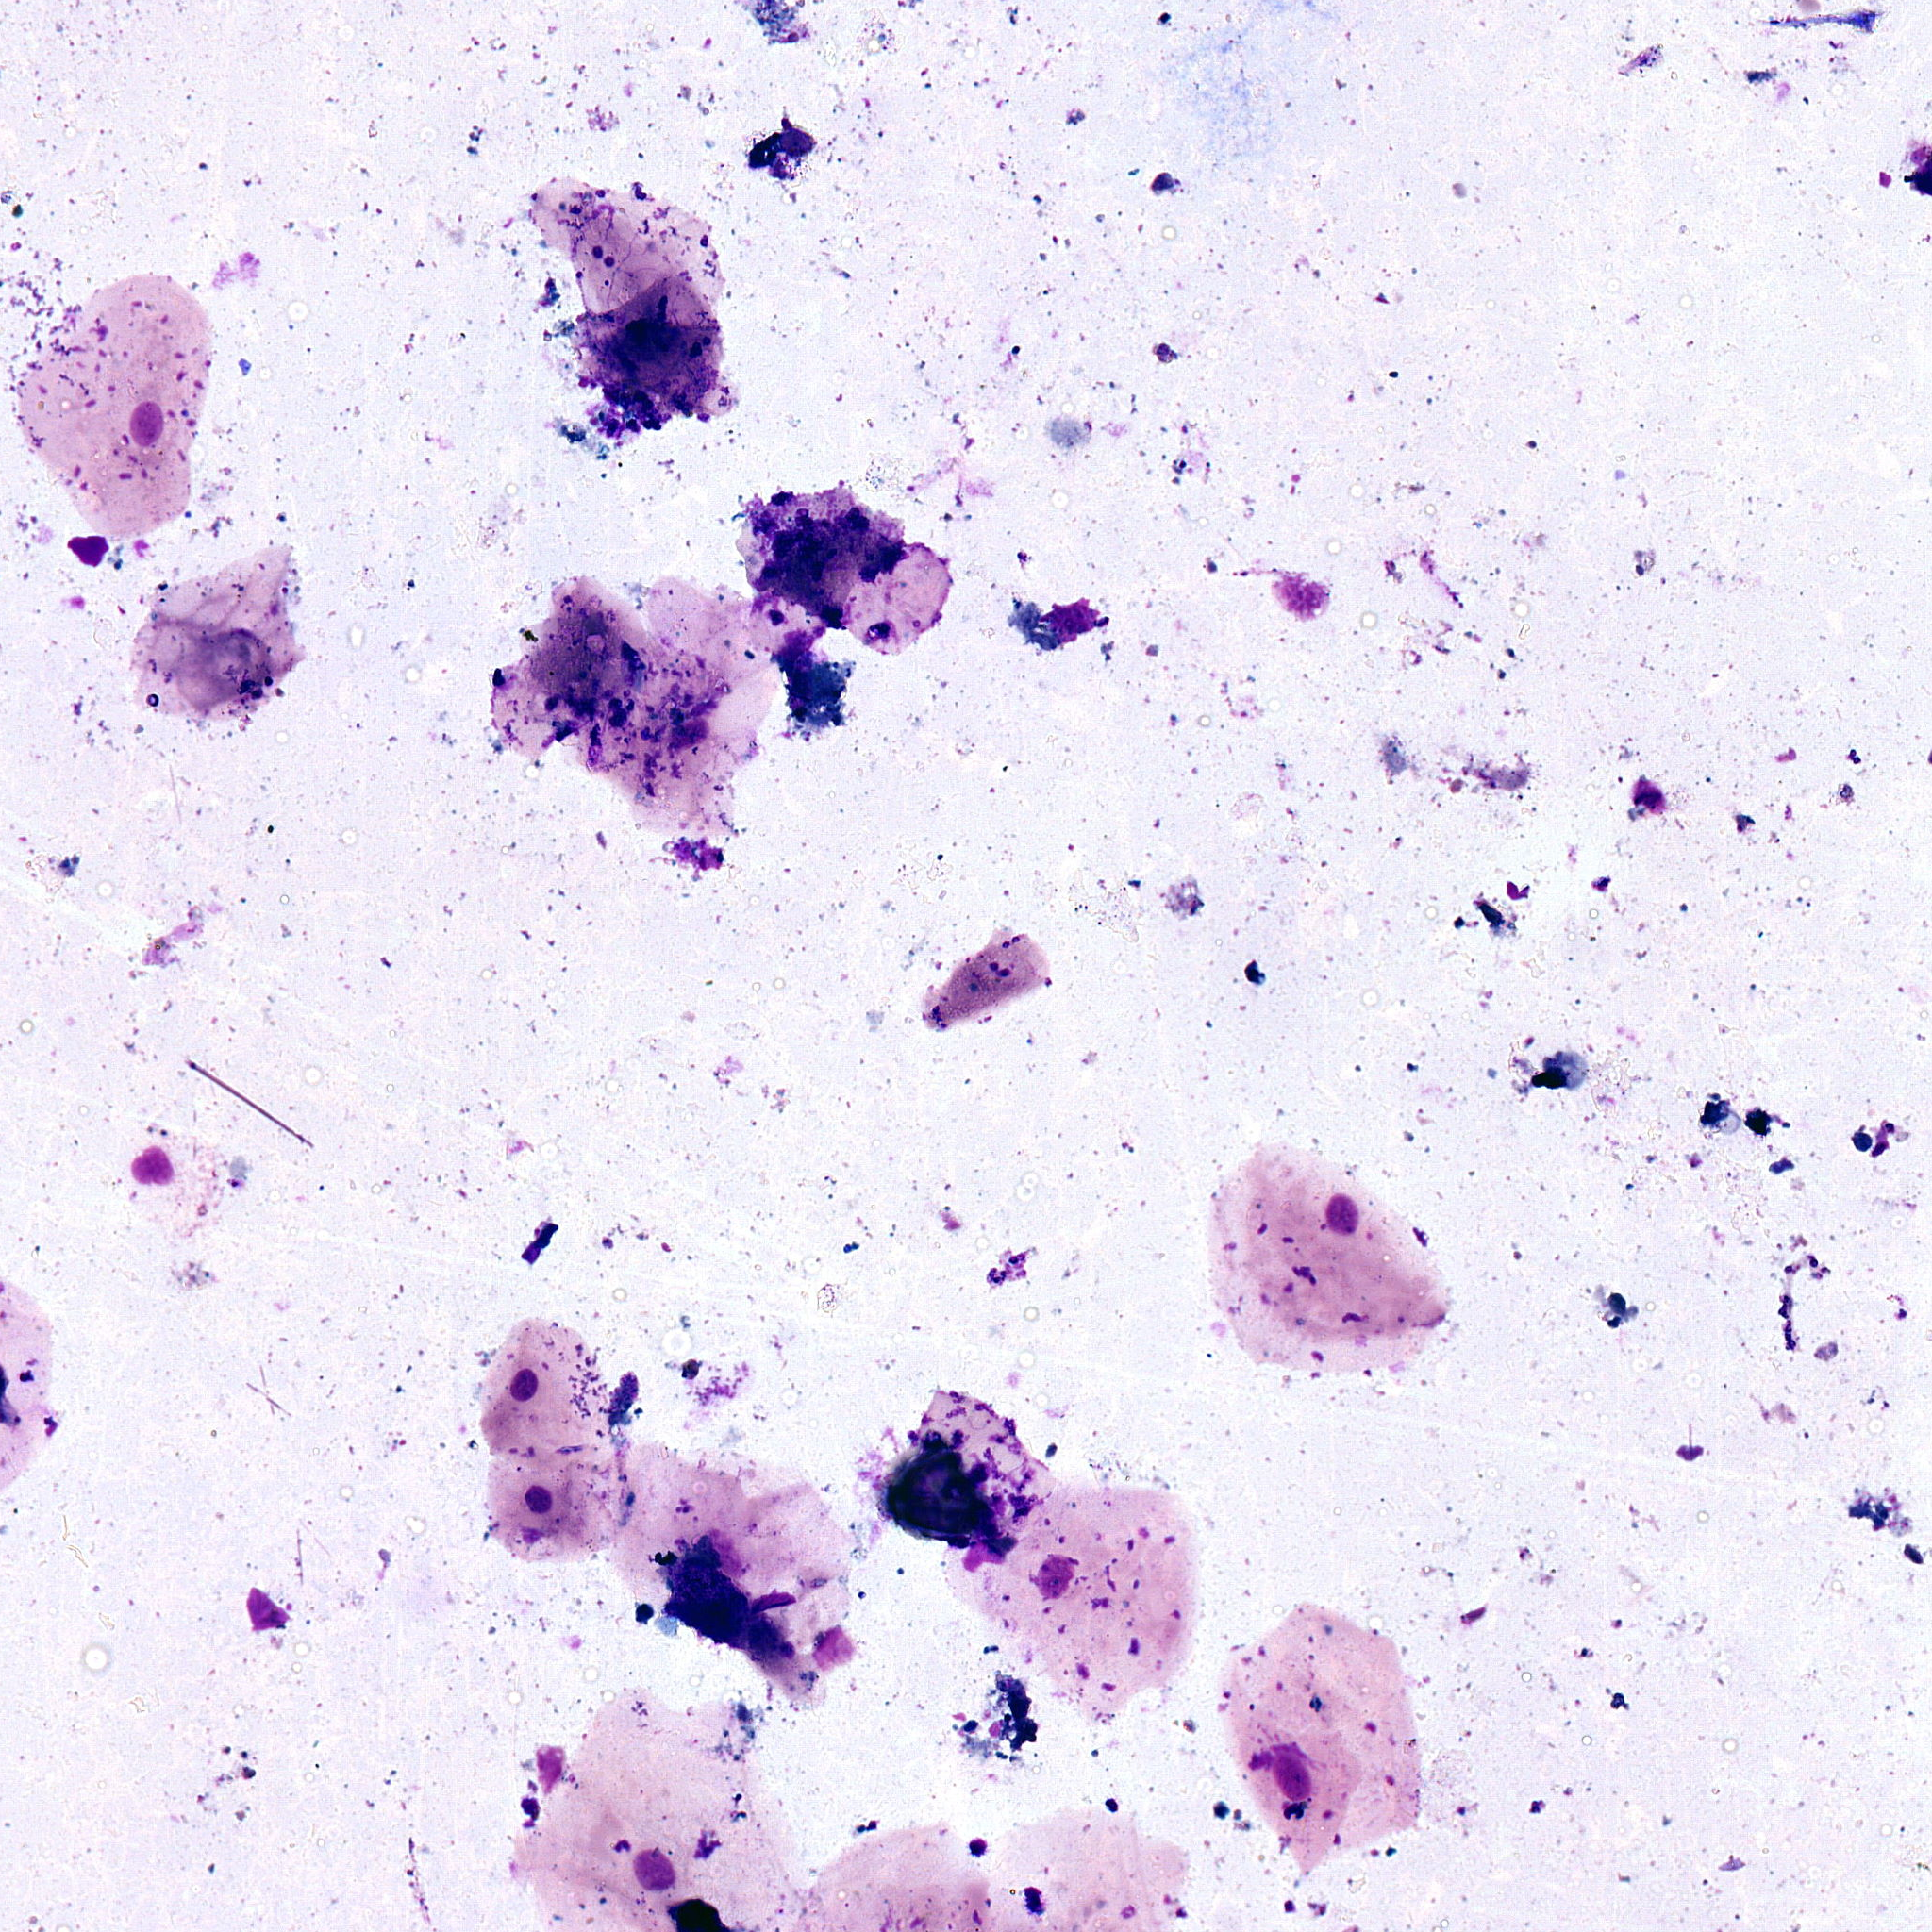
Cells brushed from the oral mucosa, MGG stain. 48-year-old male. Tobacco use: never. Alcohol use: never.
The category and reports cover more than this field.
The sample was graded category I on a scale from I to IV: normal or benign squamous epithelial cells, no cytological atypia.
Patient's initial cytology report: Normal.
Review of this slide: NILM.
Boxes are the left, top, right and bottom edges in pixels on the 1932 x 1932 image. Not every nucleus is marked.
Nuclei: left=130, top=402, right=164, bottom=449; left=673, top=720, right=709, bottom=749; left=1326, top=1192, right=1360, bottom=1236; left=508, top=1367, right=539, bottom=1402; left=525, top=1486, right=552, bottom=1515; left=1037, top=1556, right=1077, bottom=1599; left=1274, top=1745, right=1310, bottom=1799; left=634, top=1848, right=675, bottom=1890